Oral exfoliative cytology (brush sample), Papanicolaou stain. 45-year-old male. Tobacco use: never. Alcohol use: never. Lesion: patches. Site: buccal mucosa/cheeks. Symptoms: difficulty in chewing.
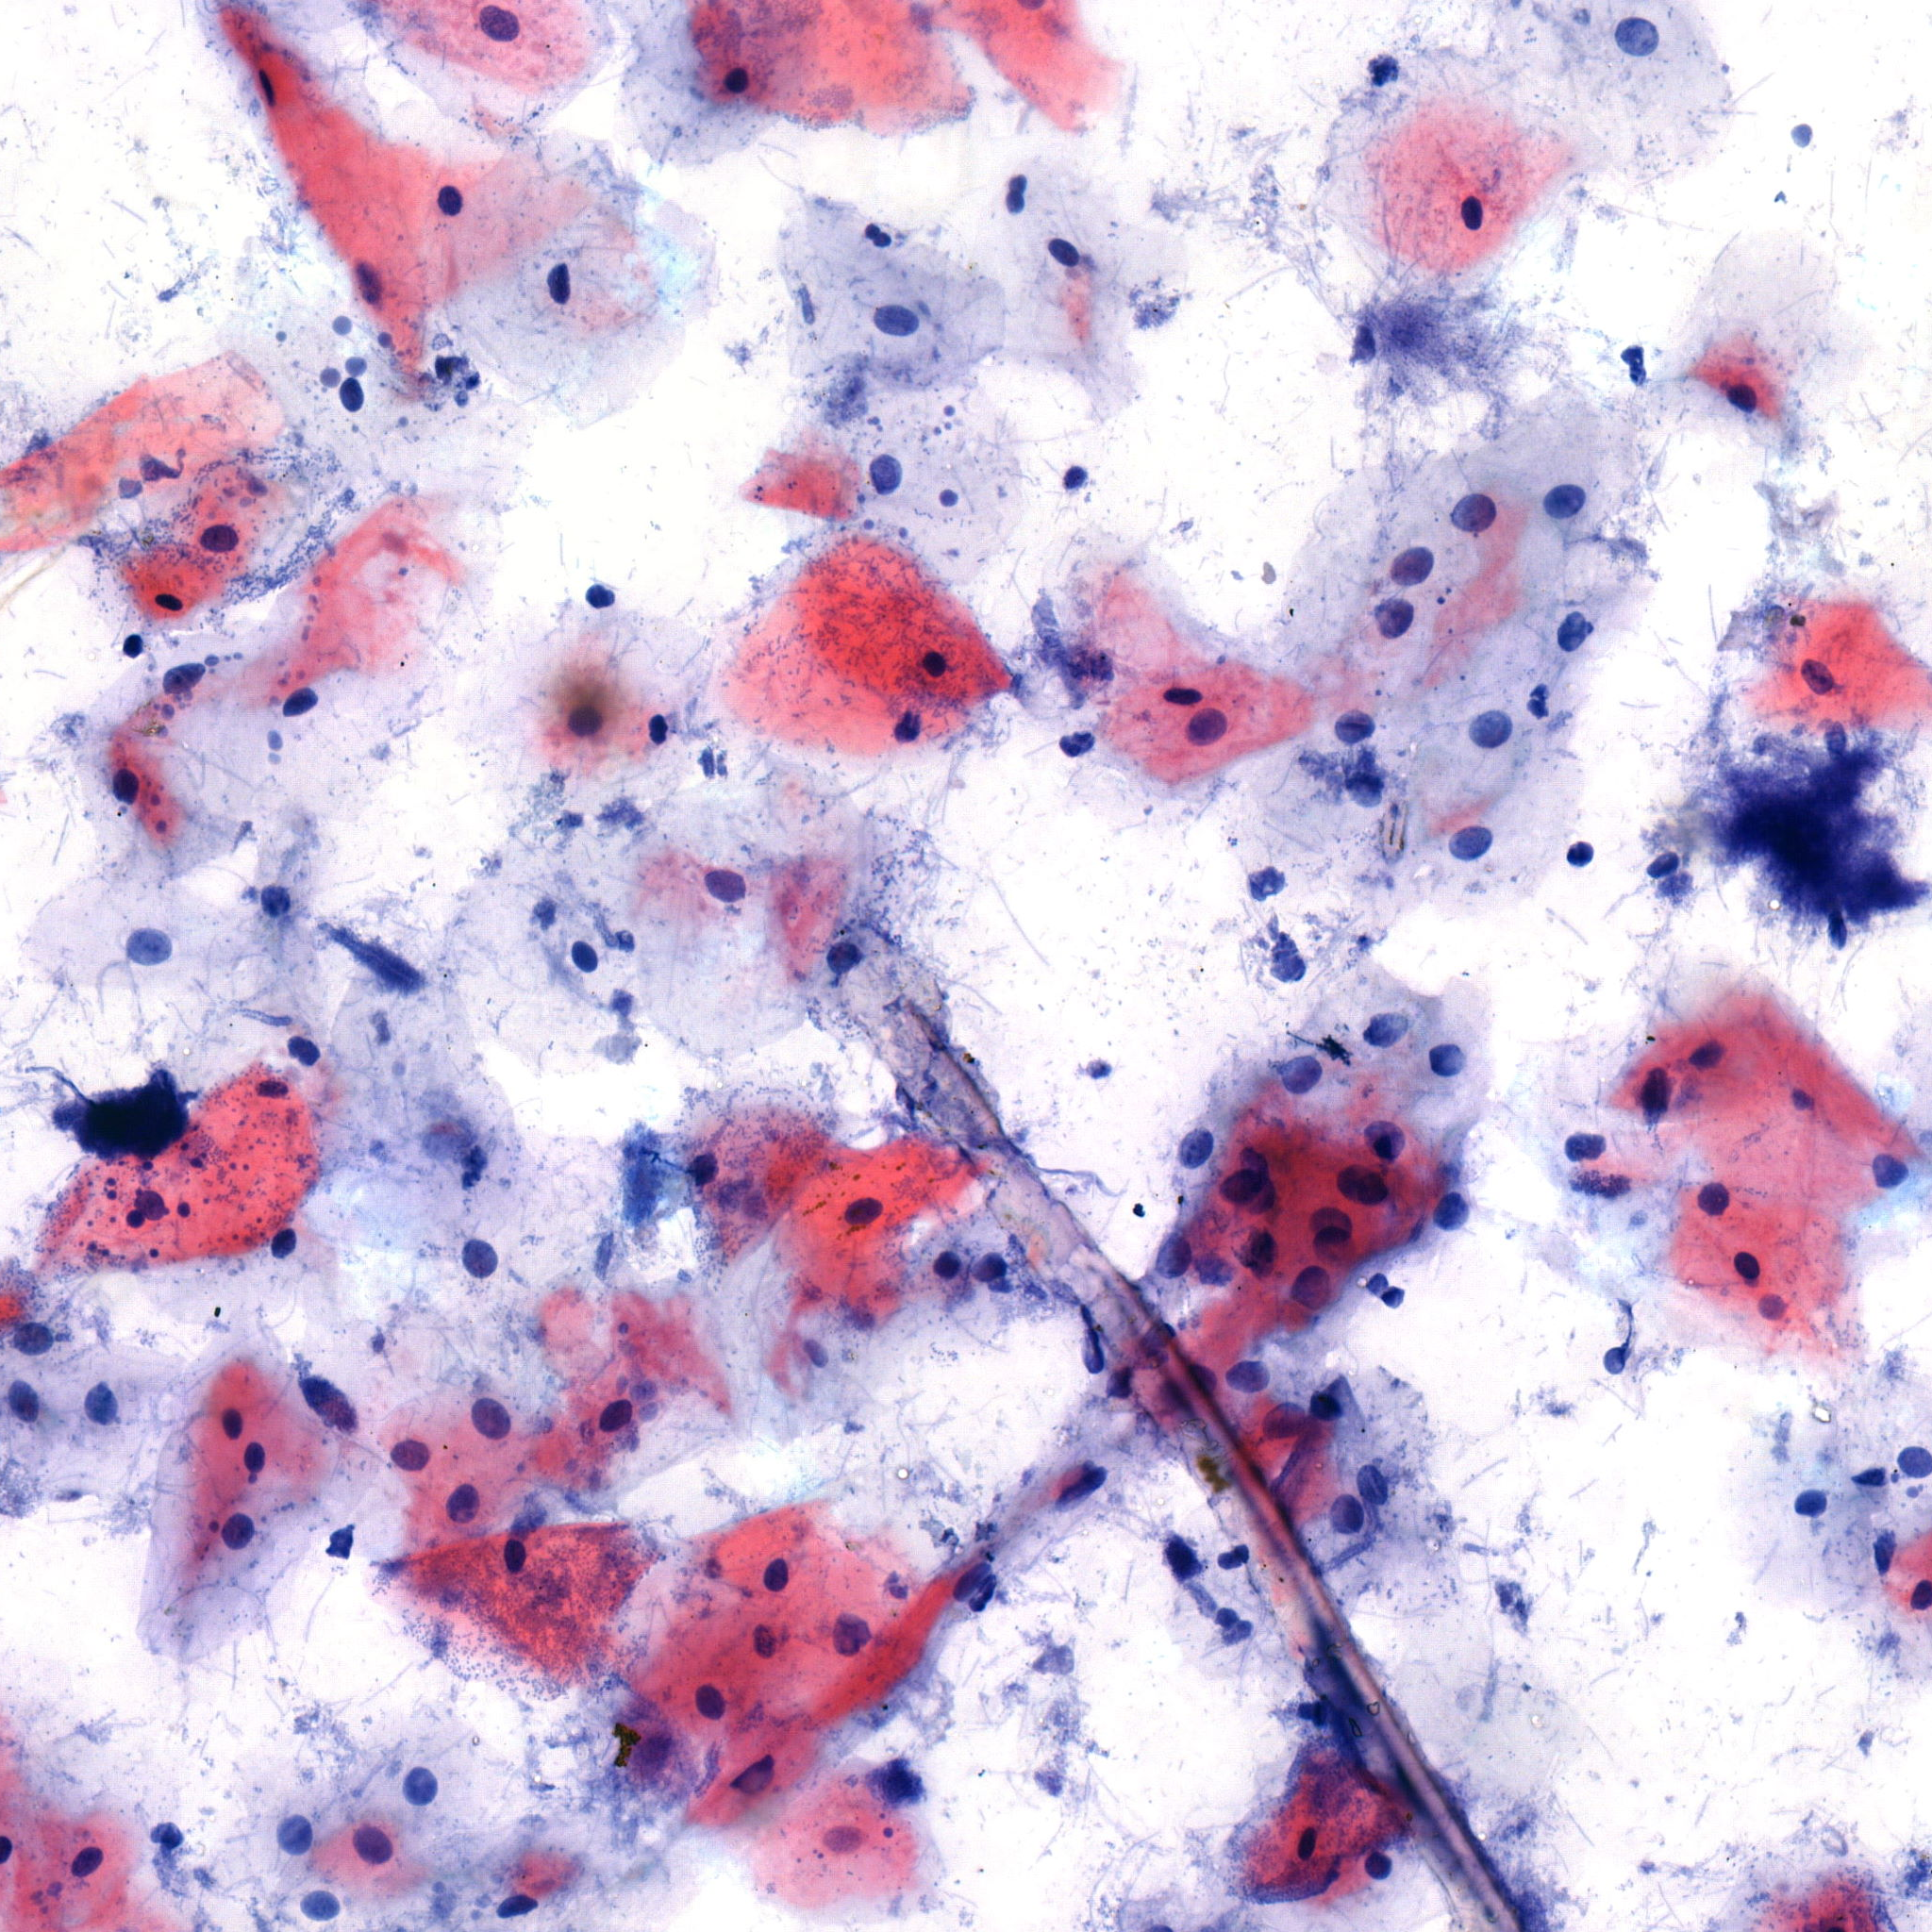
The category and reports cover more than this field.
The sample was graded category I on a scale from I to IV: benign squamous cells without atypia.
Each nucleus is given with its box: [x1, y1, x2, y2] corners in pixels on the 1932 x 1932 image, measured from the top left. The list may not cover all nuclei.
Nuclei: [477, 6, 520, 42]; [722, 67, 749, 95]; [436, 185, 463, 216]; [1460, 196, 1483, 230]; [1047, 238, 1081, 268]; [358, 264, 380, 303]; [546, 262, 571, 305]; [1725, 384, 1757, 412]; [199, 524, 240, 553]; [153, 592, 184, 612]; [920, 650, 948, 677]; [1800, 658, 1837, 695]; [282, 687, 318, 717]; [566, 702, 605, 737]; [1187, 708, 1227, 745]; [647, 714, 670, 744]; [111, 768, 140, 804]; [1689, 1040, 1724, 1070]; [1428, 1043, 1465, 1076]; [1274, 1055, 1323, 1094]; [259, 1081, 289, 1096]; [1790, 1088, 1814, 1110]; [1365, 1122, 1405, 1161]; [687, 1153, 718, 1187]; [1871, 1153, 1908, 1188]; [1337, 1165, 1389, 1205]; [1219, 1167, 1269, 1204]; [1696, 1182, 1730, 1216]; [843, 1197, 883, 1228]; [270, 1227, 296, 1257]; [460, 1239, 498, 1278]; [932, 1250, 963, 1280]; [1733, 1251, 1760, 1282]; [1290, 1265, 1334, 1312]; [1757, 1293, 1786, 1320]; [1224, 1359, 1269, 1393]; [598, 1398, 634, 1432]; [470, 1397, 511, 1440]; [221, 1408, 243, 1439]; [390, 1438, 430, 1472]; [243, 1441, 265, 1477]; [444, 1484, 479, 1523]; [1328, 1493, 1366, 1534]; [220, 1513, 256, 1549]; [503, 1537, 526, 1574]; [762, 1557, 790, 1591]; [833, 1612, 871, 1656]; [753, 1624, 778, 1657]; [694, 1683, 726, 1720]; [730, 1755, 774, 1797]; [822, 1824, 864, 1854]; [1297, 1827, 1317, 1859]; [70, 1846, 104, 1877]; [1364, 1850, 1392, 1879]
First report, for the patient: Normal.
Second report, for this slide: NILM.